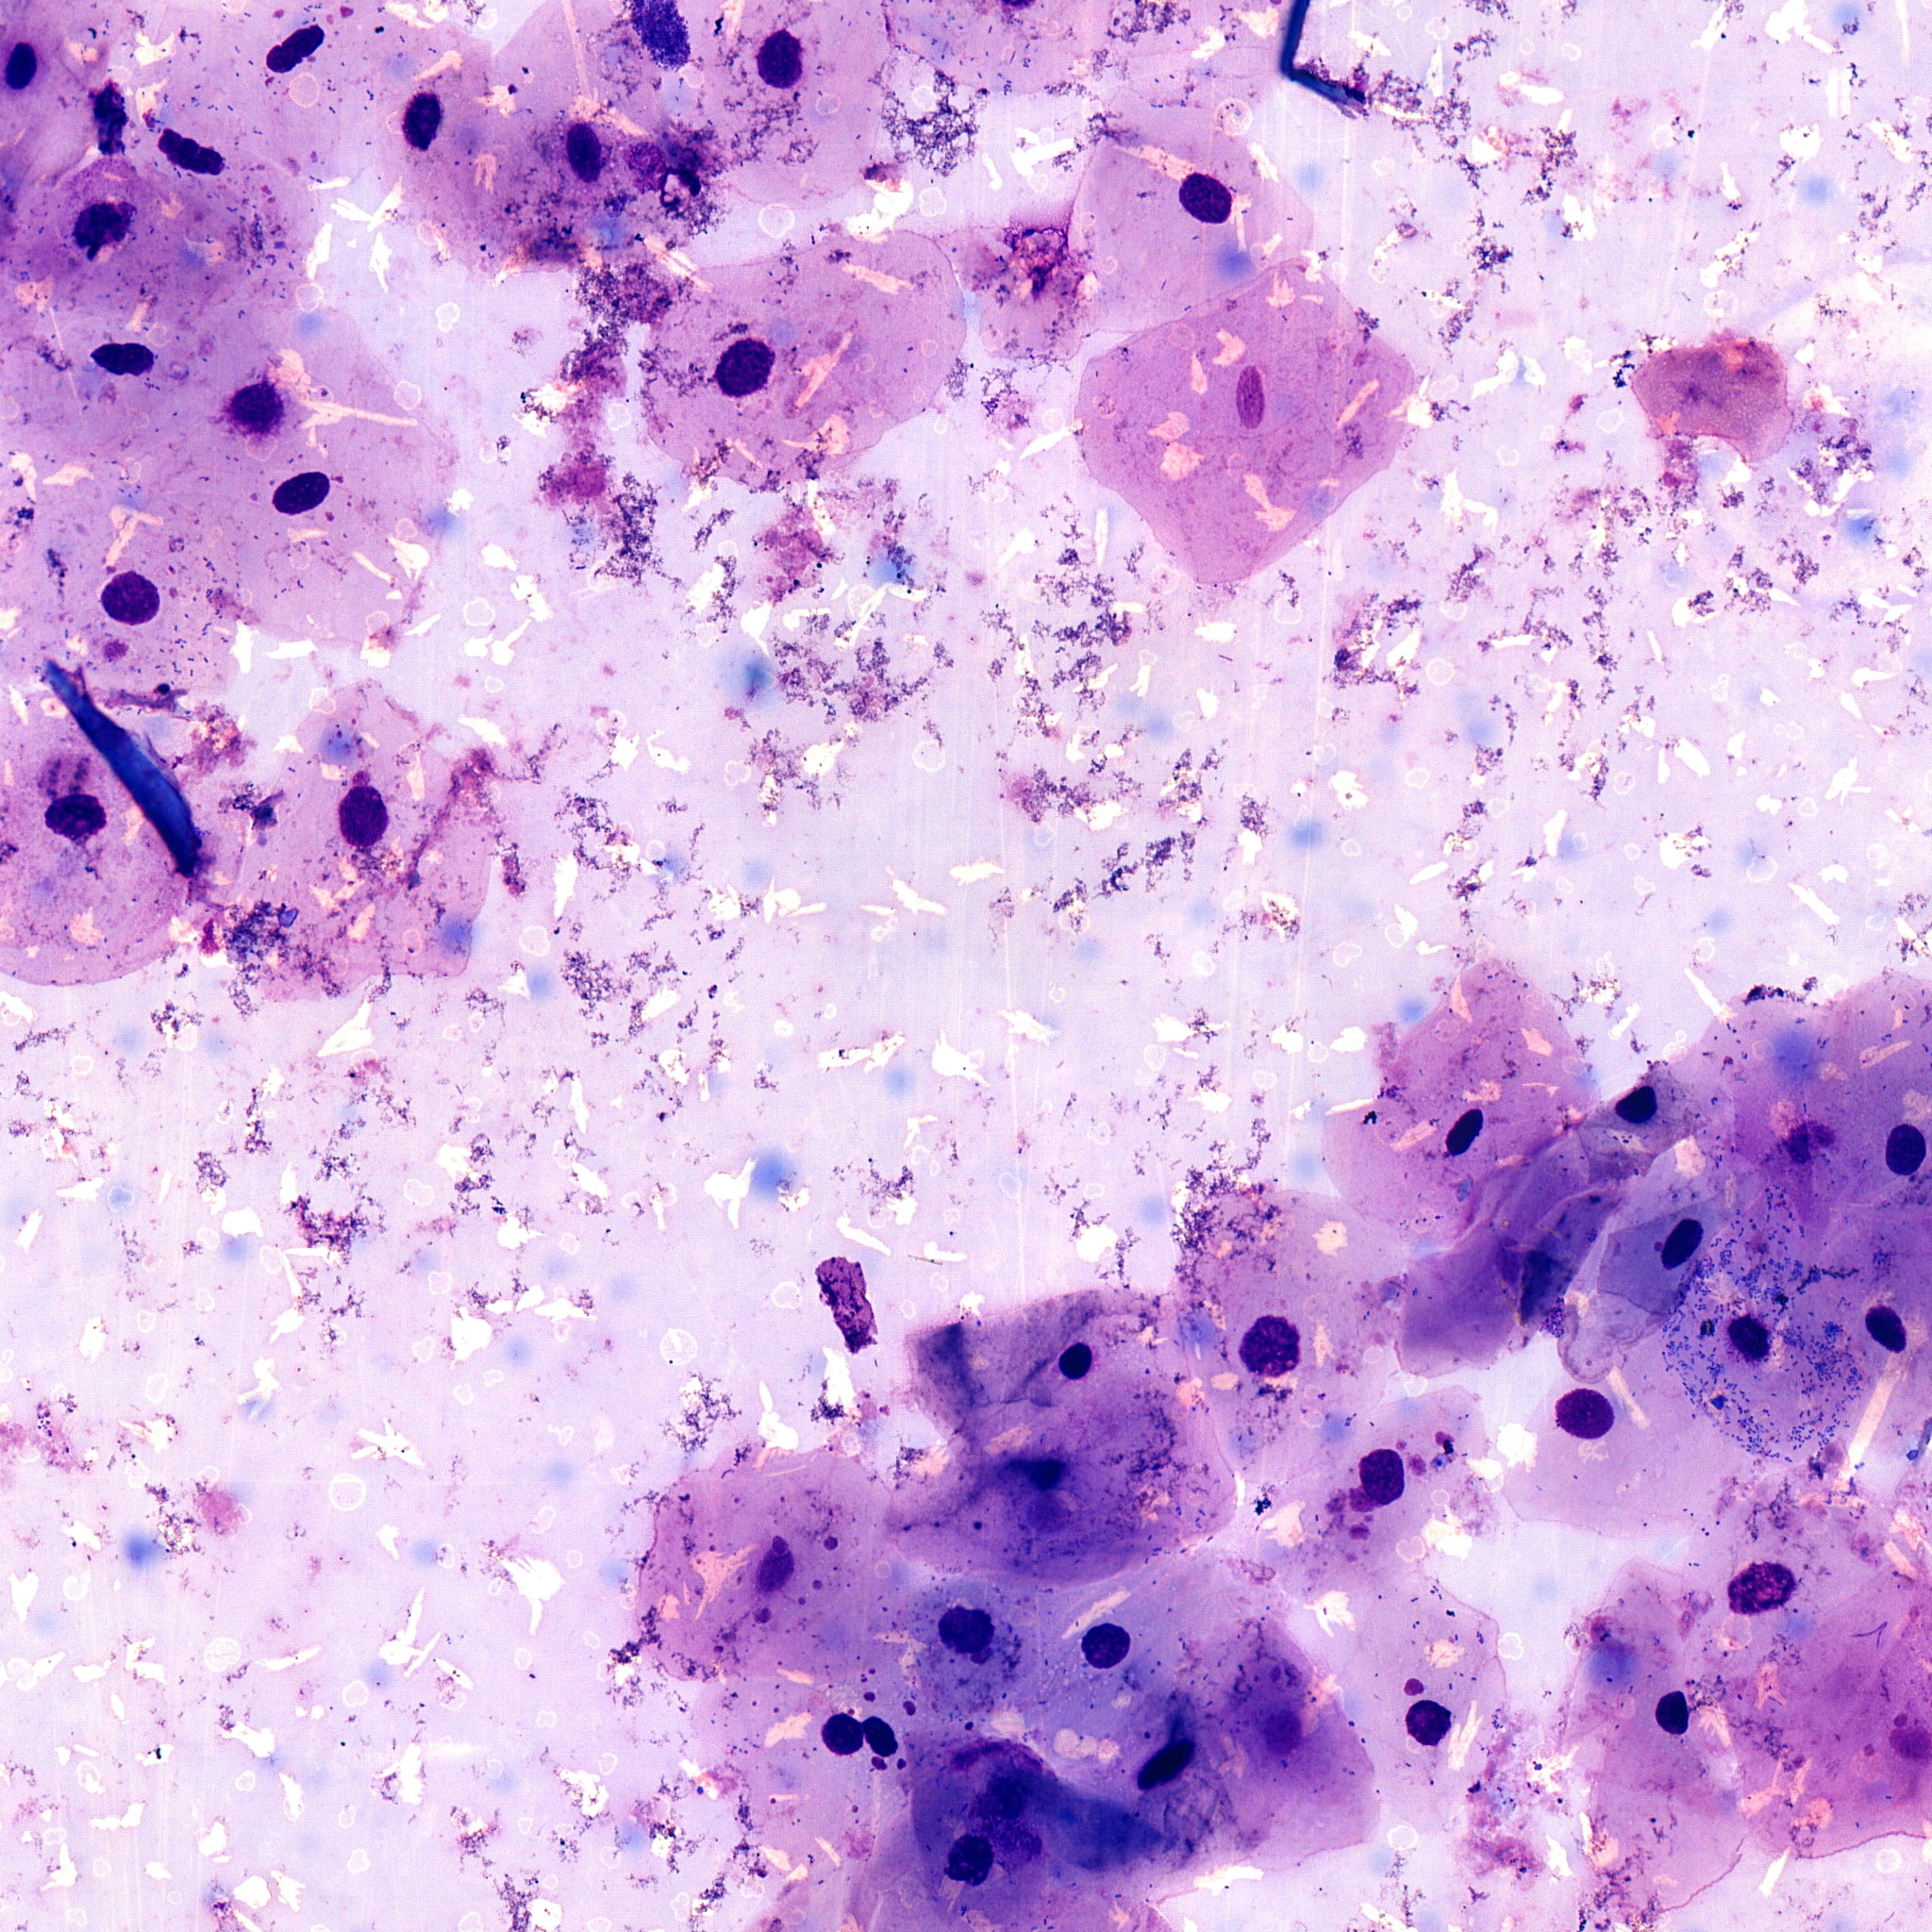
Oral exfoliative cytology (brush sample), May-Grünwald-Giemsa stain.
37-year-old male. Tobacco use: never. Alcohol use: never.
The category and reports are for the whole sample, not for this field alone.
The sample was graded category I on a scale from I to IV: benign squamous cells without atypia.
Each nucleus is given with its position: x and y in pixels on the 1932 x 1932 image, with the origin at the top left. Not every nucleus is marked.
Nuclei: x=779, y=58; x=21, y=66; x=422, y=121; x=585, y=152; x=1205, y=198; x=100, y=226; x=123, y=358; x=744, y=367; x=1251, y=399; x=254, y=408; x=302, y=493; x=130, y=597; x=363, y=816; x=75, y=817; x=1635, y=1103; x=1464, y=1132; x=1906, y=1149; x=1682, y=1243; x=1885, y=1329; x=1749, y=1339; x=1269, y=1350; x=1075, y=1360; x=1584, y=1413; x=1046, y=1474; x=1381, y=1477; x=776, y=1573; x=1763, y=1589; x=966, y=1634; x=1105, y=1645; x=1672, y=1713; x=1428, y=1722; x=1282, y=1732; x=842, y=1734; x=1911, y=1744; x=1166, y=1763; x=970, y=1859
Patient's initial cytology report: Superficial squamous epithelial cells in an amorphous background.
Review of this slide: NILM.